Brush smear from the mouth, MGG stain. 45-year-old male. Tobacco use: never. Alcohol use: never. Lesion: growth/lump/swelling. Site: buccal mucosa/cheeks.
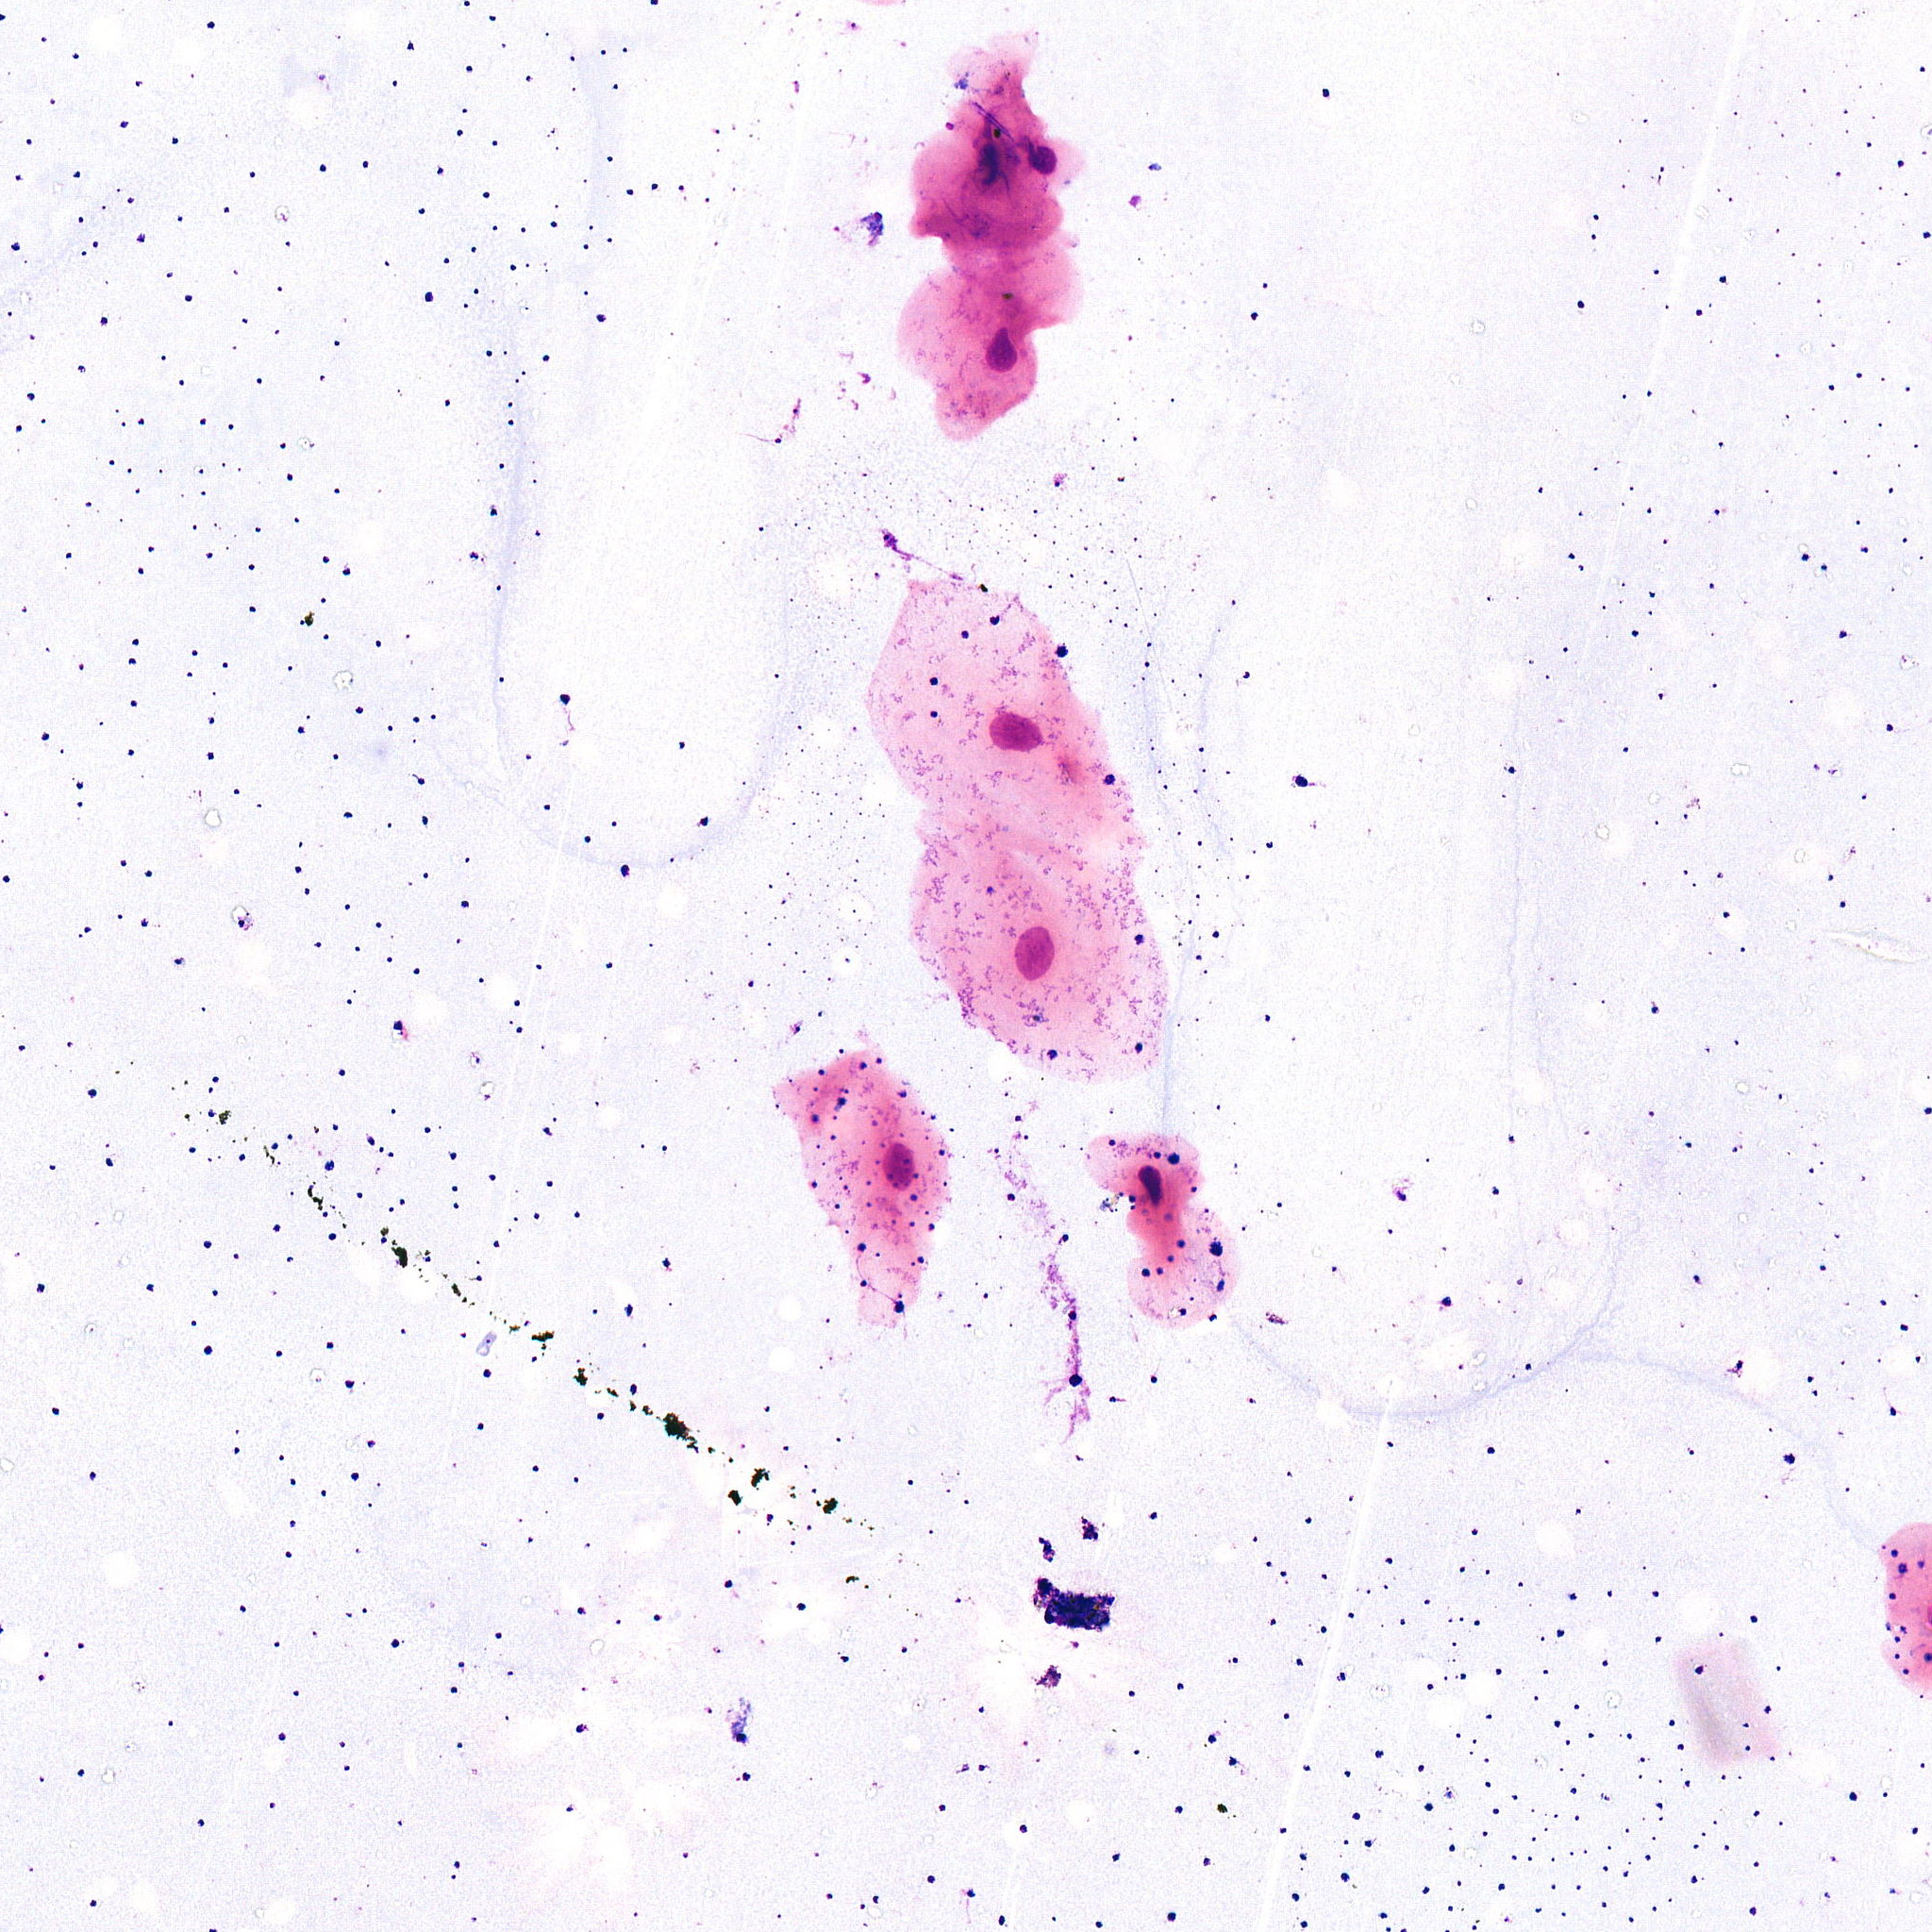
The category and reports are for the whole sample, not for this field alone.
Sample category I (scale I to IV): benign squamous cells without atypia.
Patient's initial cytology report: Normal.
Review of this slide: Normal.
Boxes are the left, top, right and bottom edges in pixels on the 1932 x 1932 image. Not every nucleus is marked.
Nuclei: left=1034, top=147, right=1056, bottom=173; left=988, top=329, right=1016, bottom=370; left=990, top=712, right=1041, bottom=752; left=1016, top=925, right=1056, bottom=980; left=881, top=1141, right=915, bottom=1192; left=1139, top=1166, right=1161, bottom=1198